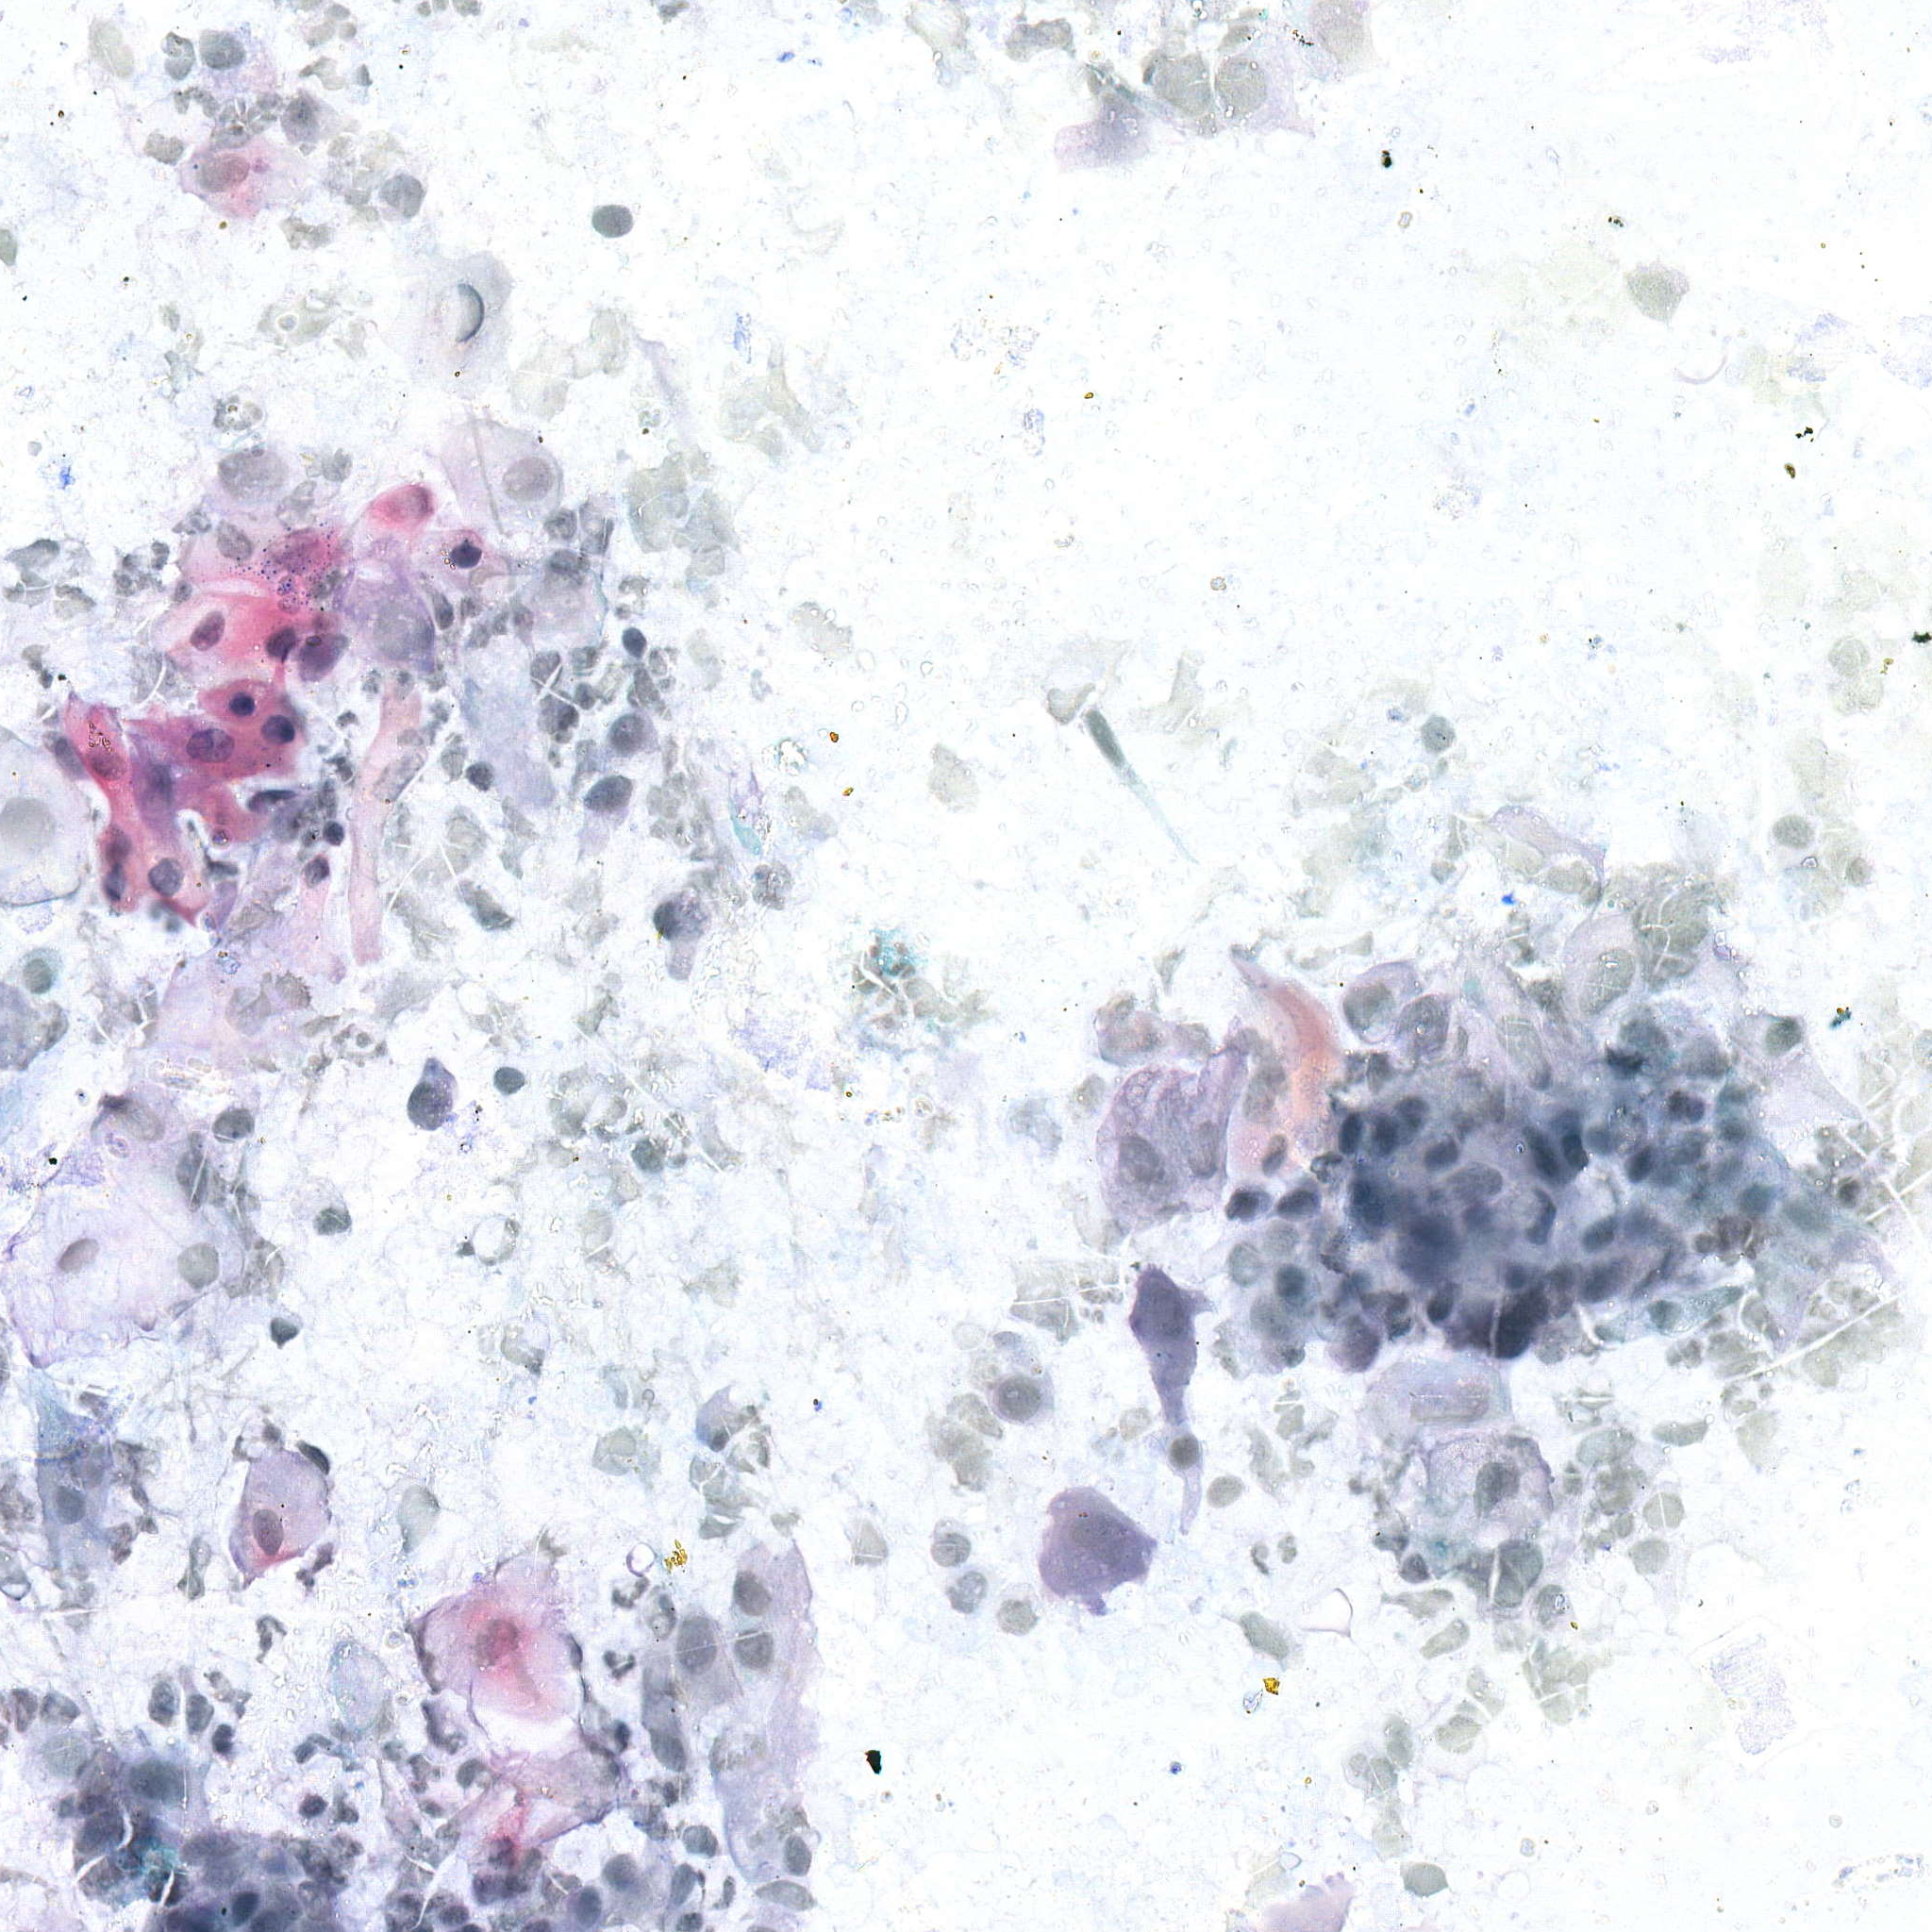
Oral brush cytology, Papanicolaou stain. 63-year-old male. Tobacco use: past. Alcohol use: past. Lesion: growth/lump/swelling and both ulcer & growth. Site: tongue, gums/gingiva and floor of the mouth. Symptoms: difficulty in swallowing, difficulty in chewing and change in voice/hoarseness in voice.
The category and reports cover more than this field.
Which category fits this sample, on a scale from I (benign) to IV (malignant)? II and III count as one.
Category IV: malignant cells.
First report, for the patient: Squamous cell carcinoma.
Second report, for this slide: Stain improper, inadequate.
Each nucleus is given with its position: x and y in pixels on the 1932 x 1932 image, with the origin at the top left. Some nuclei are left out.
Nuclei: x=528, y=479; x=233, y=542; x=465, y=556; x=208, y=630; x=281, y=641; x=241, y=704; x=278, y=729; x=211, y=745; x=166, y=878; x=268, y=1532; x=496, y=1641; x=695, y=1641; x=755, y=1649